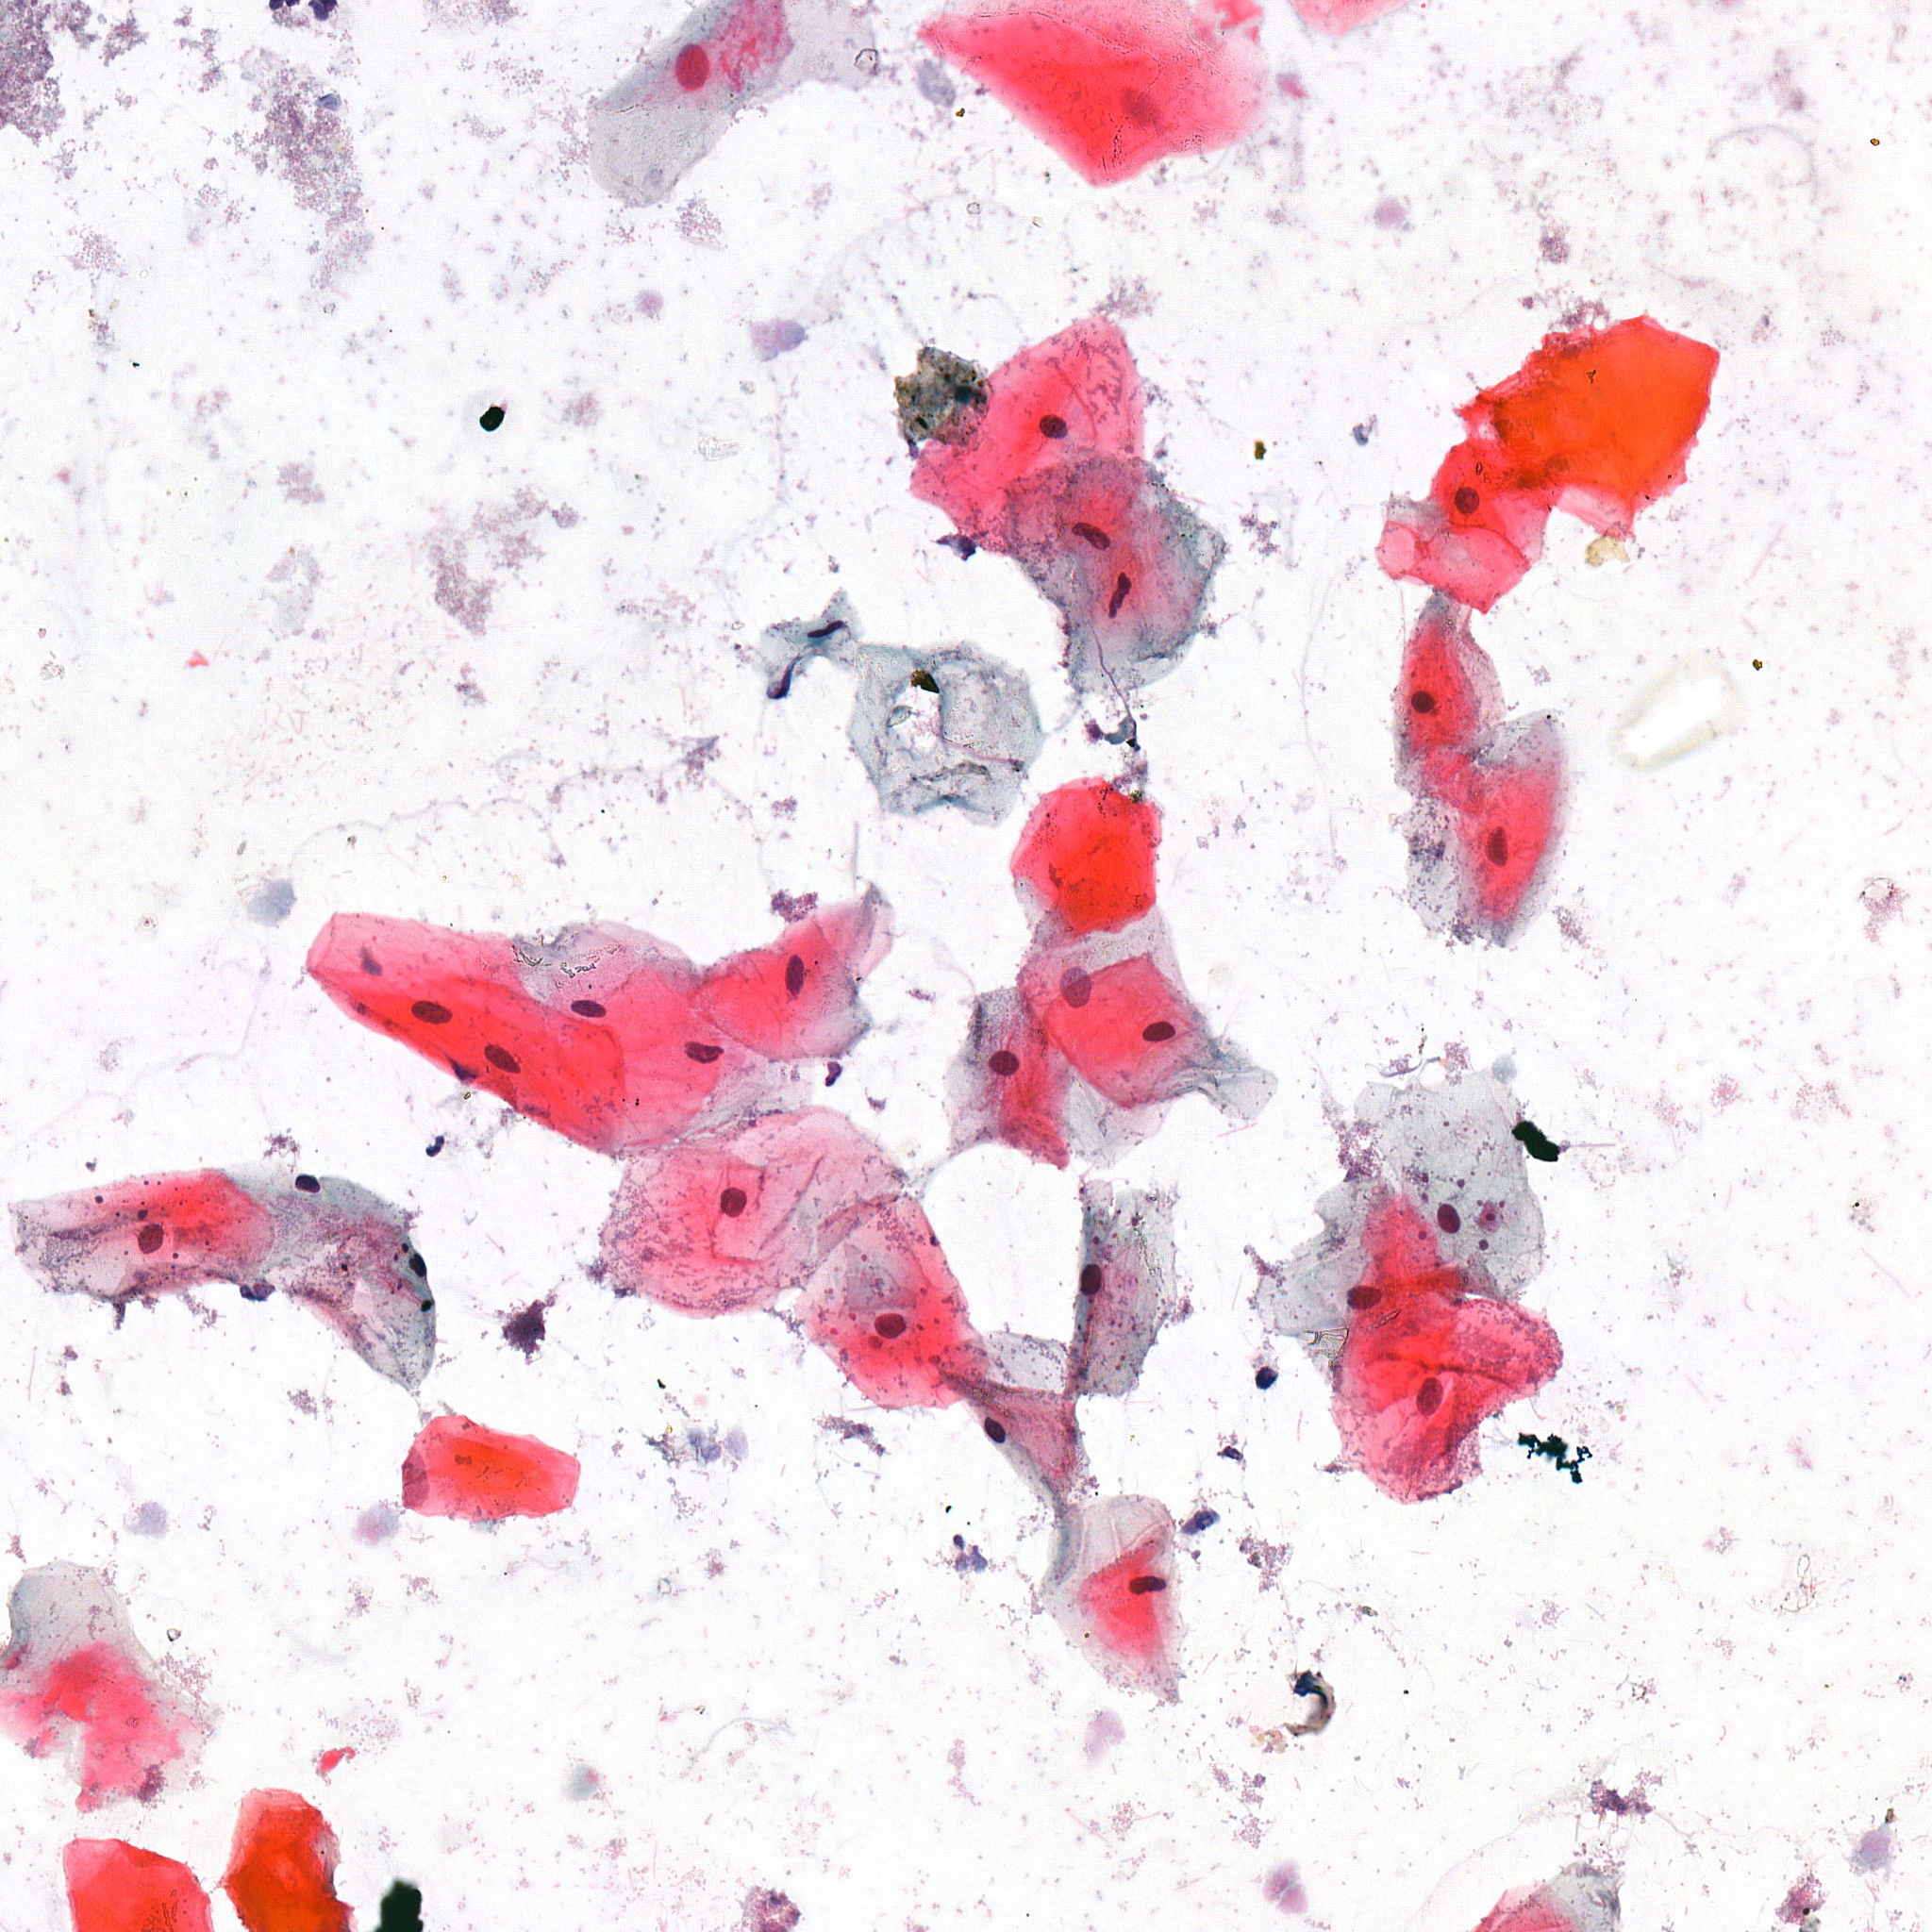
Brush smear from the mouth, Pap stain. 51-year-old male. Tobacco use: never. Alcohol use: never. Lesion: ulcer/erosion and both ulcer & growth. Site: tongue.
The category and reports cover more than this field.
The sample was graded category IV on a scale from I to IV: malignant cells.
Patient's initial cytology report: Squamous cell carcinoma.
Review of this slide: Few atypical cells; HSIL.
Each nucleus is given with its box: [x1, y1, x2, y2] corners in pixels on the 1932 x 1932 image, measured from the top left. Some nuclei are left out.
Nuclei: [675, 43, 709, 92]; [1121, 89, 1159, 125]; [1038, 413, 1069, 441]; [1454, 487, 1480, 516]; [1071, 522, 1111, 550]; [1409, 689, 1435, 713]; [1484, 826, 1508, 869]; [784, 955, 805, 997]; [1058, 967, 1093, 1009]; [571, 1000, 606, 1018]; [410, 1001, 453, 1024]; [1141, 1021, 1176, 1042]; [684, 1041, 724, 1065]; [483, 1044, 522, 1074]; [987, 1051, 1020, 1077]; [719, 1187, 748, 1219]; [1437, 1204, 1460, 1234]; [137, 1223, 164, 1256]; [1080, 1263, 1102, 1296]; [1346, 1285, 1382, 1311]; [874, 1313, 908, 1339]; [1415, 1376, 1443, 1418]; [1128, 1575, 1166, 1596]